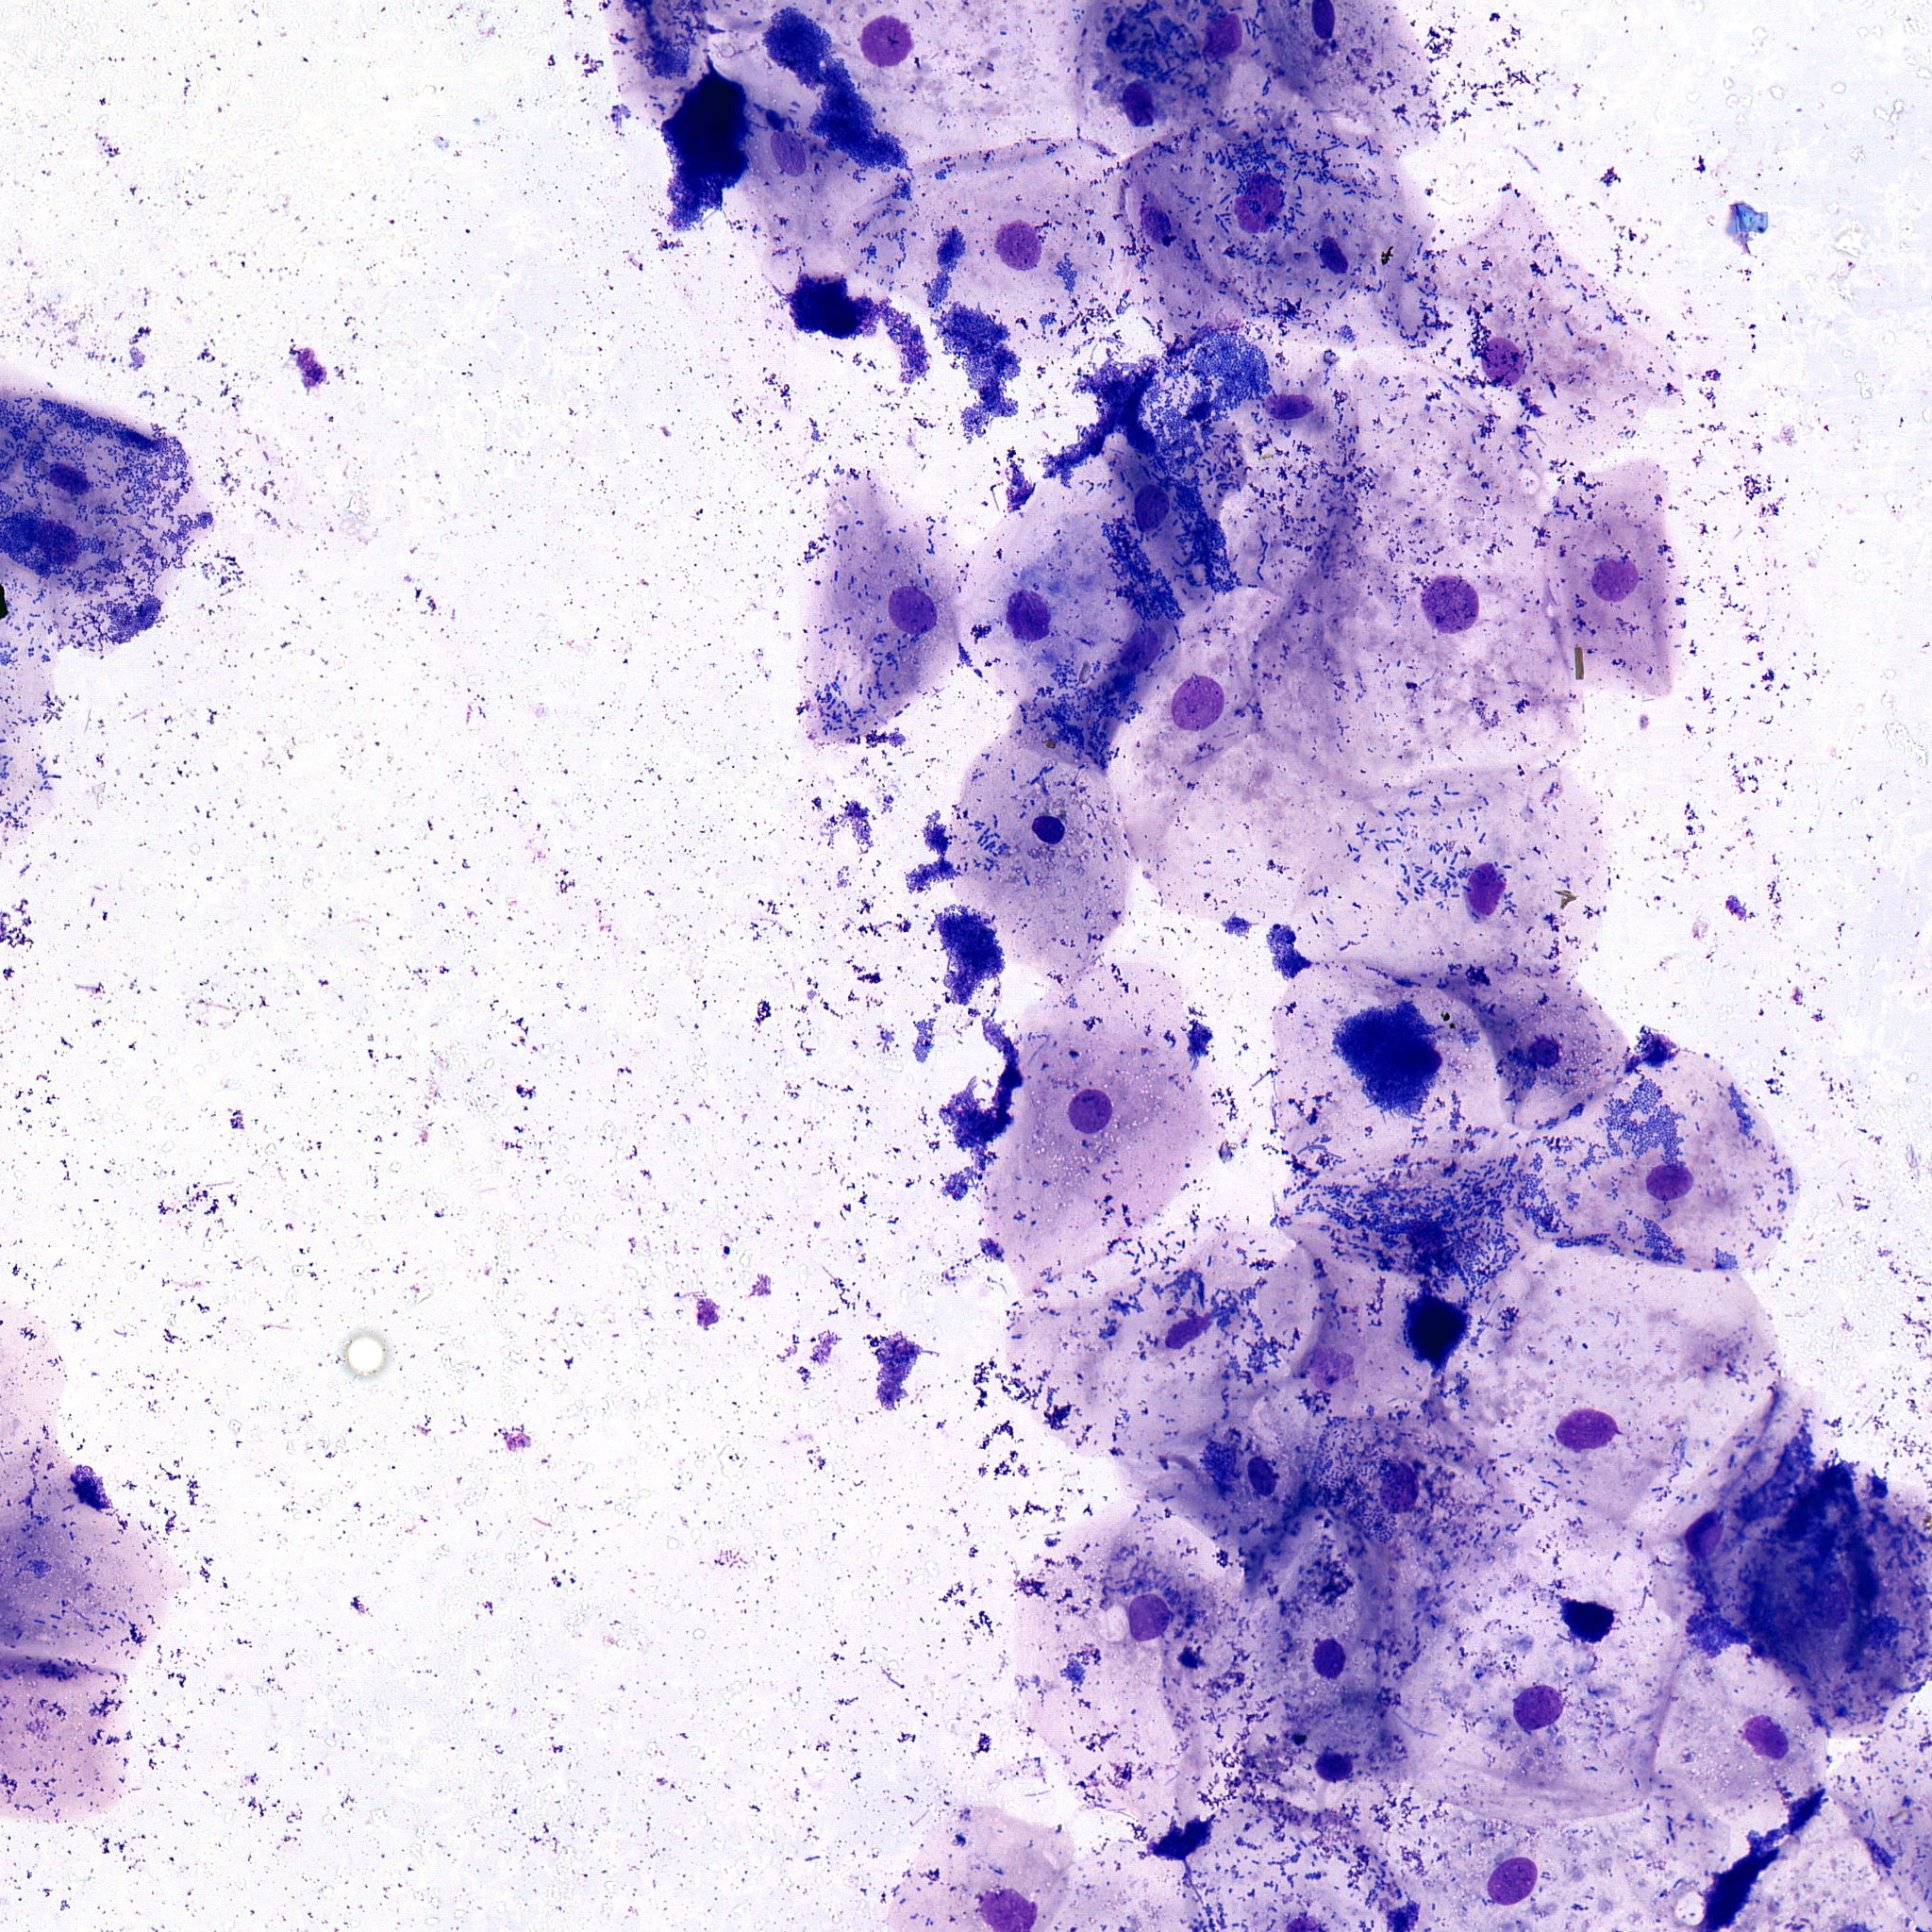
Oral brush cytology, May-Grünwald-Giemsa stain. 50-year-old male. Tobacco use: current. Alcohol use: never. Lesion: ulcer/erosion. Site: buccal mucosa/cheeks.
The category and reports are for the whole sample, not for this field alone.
Cytological category of the sample: I of IV, normal or benign squamous epithelial cells, no cytological atypia.
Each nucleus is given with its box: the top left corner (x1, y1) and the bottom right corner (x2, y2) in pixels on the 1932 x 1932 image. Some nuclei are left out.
Nuclei: x1=1310, y1=0, x2=1337, y2=39; x1=1203, y1=13, x2=1241, y2=55; x1=861, y1=16, x2=913, y2=67; x1=1124, y1=80, x2=1154, y2=127; x1=770, y1=130, x2=807, y2=176; x1=1234, y1=174, x2=1286, y2=234; x1=1138, y1=205, x2=1176, y2=246; x1=993, y1=221, x2=1042, y2=273; x1=1320, y1=237, x2=1348, y2=274; x1=1482, y1=337, x2=1524, y2=386; x1=1265, y1=393, x2=1315, y2=421; x1=49, y1=461, x2=90, y2=493; x1=1135, y1=486, x2=1168, y2=531; x1=1591, y1=559, x2=1640, y2=602; x1=1423, y1=575, x2=1479, y2=634; x1=888, y1=587, x2=937, y2=633; x1=1007, y1=591, x2=1051, y2=641; x1=1171, y1=675, x2=1224, y2=731; x1=1032, y1=816, x2=1063, y2=844; x1=1467, y1=861, x2=1506, y2=915; x1=1529, y1=1039, x2=1559, y2=1067; x1=1067, y1=1089, x2=1112, y2=1133; x1=1645, y1=1163, x2=1694, y2=1202; x1=1556, y1=1407, x2=1619, y2=1454; x1=1247, y1=1457, x2=1275, y2=1495; x1=1379, y1=1463, x2=1418, y2=1513; x1=1127, y1=1594, x2=1170, y2=1642; x1=1312, y1=1639, x2=1345, y2=1679; x1=1512, y1=1685, x2=1564, y2=1729; x1=1741, y1=1716, x2=1790, y2=1758; x1=1315, y1=1752, x2=1353, y2=1781; x1=1488, y1=1857, x2=1537, y2=1905; x1=981, y1=1887, x2=1039, y2=1932
First report, for the patient: Normal.
Second report, for this slide: NILM.